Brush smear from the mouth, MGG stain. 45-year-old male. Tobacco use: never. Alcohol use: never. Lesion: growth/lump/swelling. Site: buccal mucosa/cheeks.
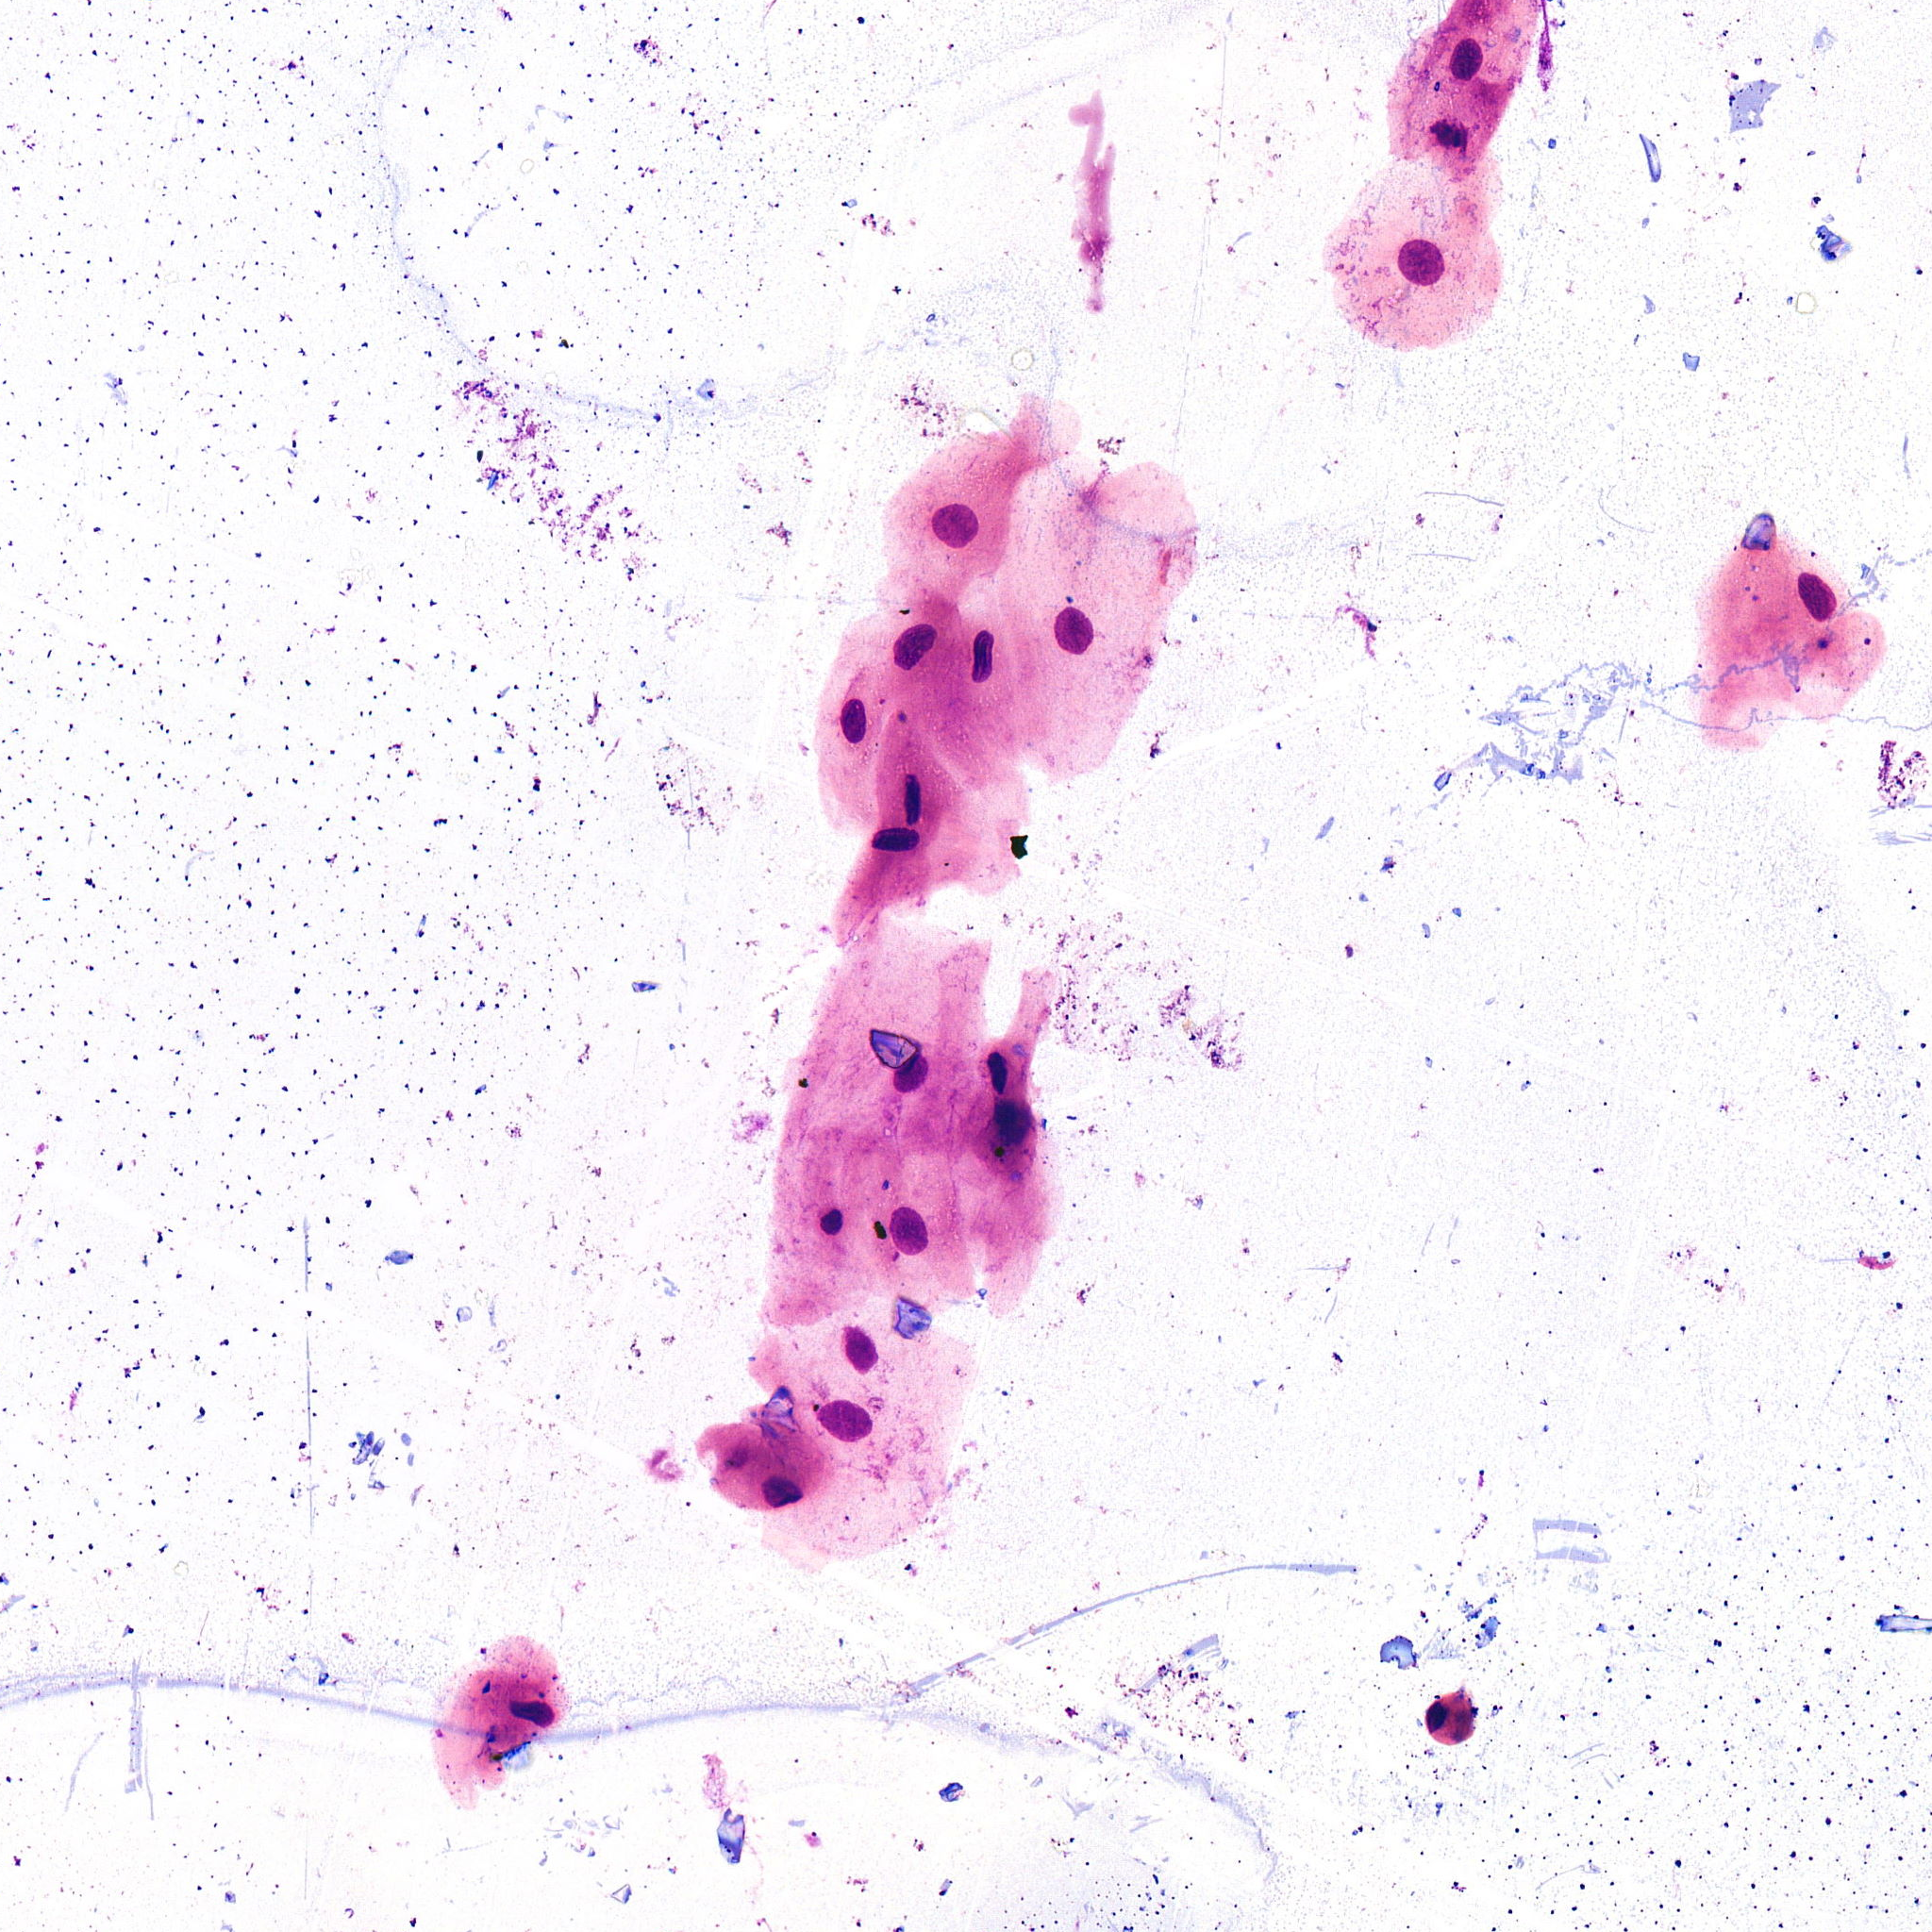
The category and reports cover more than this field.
Cytological category of the sample: I of IV, normal or benign squamous epithelial cells, no cytological atypia.
First report, for the patient: Normal.
Second report, for this slide: Normal.
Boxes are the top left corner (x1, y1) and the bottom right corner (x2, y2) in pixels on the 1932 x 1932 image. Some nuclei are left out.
Nuclei: x1=1451, y1=38, x2=1484, y2=81; x1=1396, y1=238, x2=1444, y2=286; x1=931, y1=502, x2=980, y2=549; x1=1797, y1=572, x2=1837, y2=623; x1=1054, y1=607, x2=1094, y2=655; x1=894, y1=625, x2=935, y2=669; x1=840, y1=697, x2=867, y2=745; x1=872, y1=828, x2=919, y2=851; x1=892, y1=1052, x2=930, y2=1095; x1=821, y1=1211, x2=842, y2=1233; x1=890, y1=1206, x2=927, y2=1256; x1=841, y1=1326, x2=877, y2=1375; x1=815, y1=1400, x2=873, y2=1442; x1=764, y1=1476, x2=800, y2=1506; x1=513, y1=1701, x2=554, y2=1726